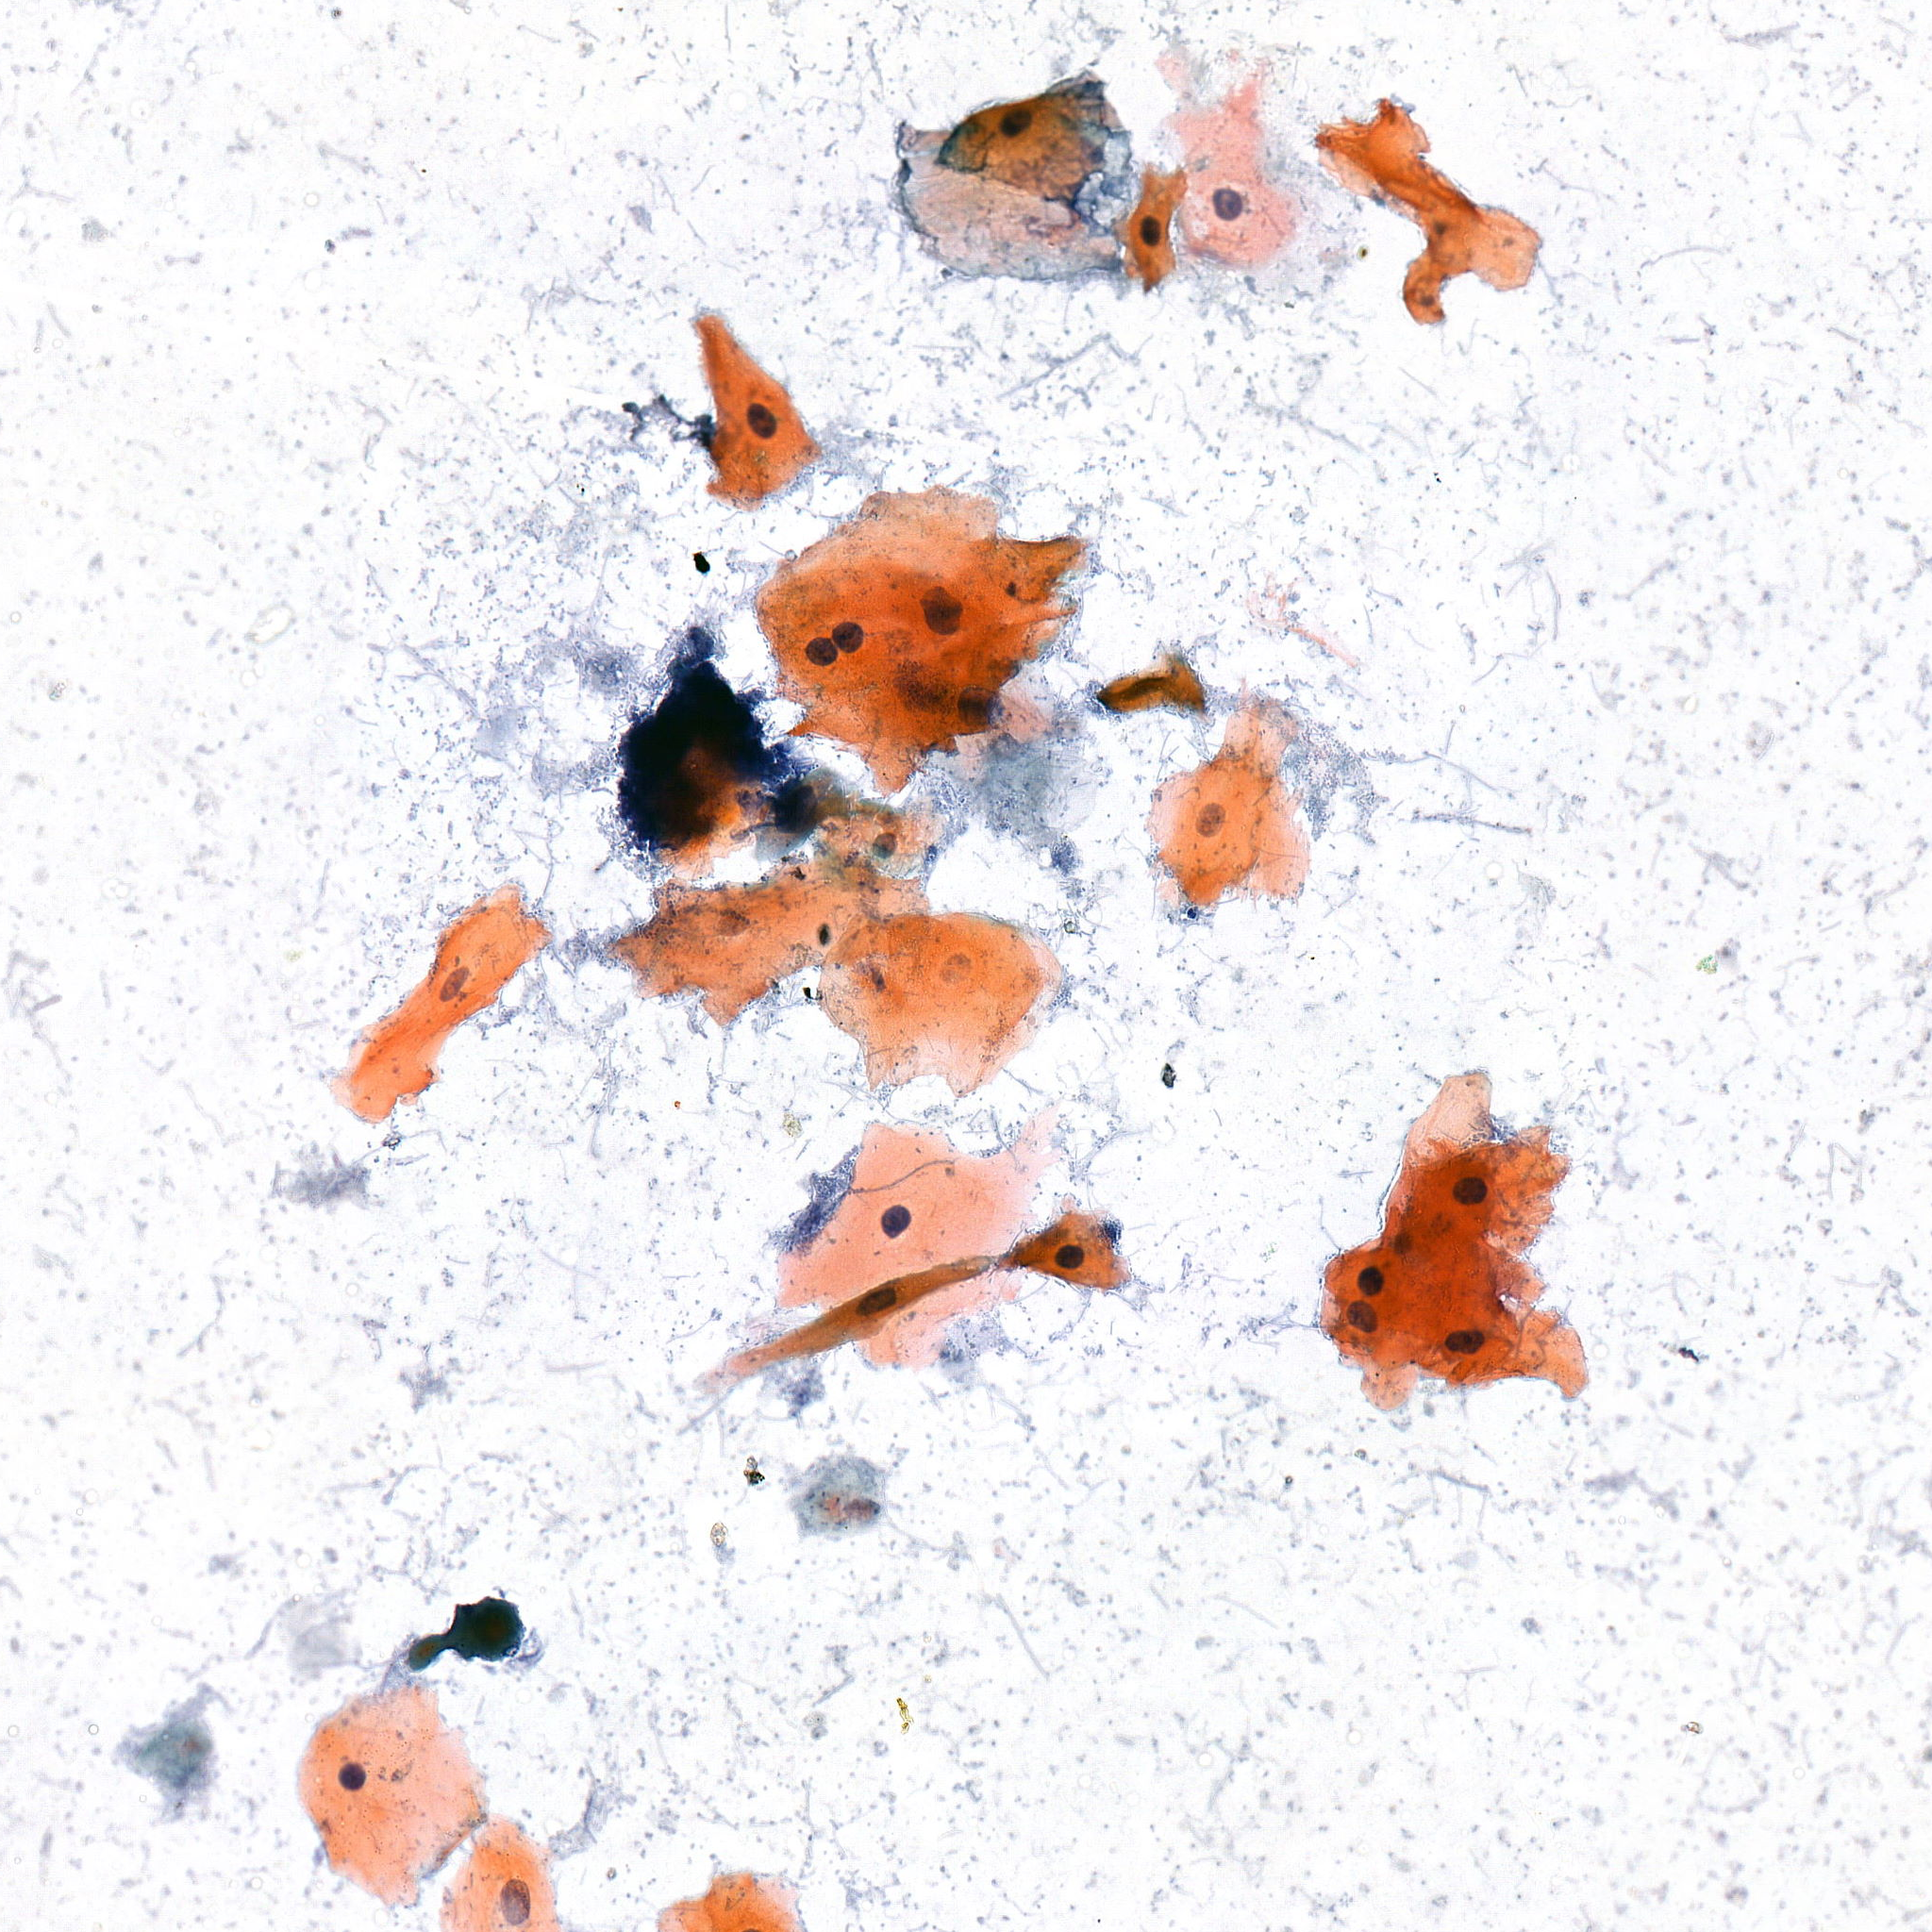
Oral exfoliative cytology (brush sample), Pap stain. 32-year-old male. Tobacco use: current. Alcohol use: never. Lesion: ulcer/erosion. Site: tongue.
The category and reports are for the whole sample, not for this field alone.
Cytological category of the sample: I of IV, normal or benign squamous epithelial cells, no cytological atypia.
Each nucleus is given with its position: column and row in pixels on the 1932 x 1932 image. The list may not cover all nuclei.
Nuclei: column 1016, row 123; column 1227, row 205; column 1151, row 231; column 761, row 421; column 942, row 611; column 848, row 637; column 822, row 651; column 978, row 705; column 1211, row 820; column 885, row 846; column 957, row 969; column 454, row 983; column 1470, row 1191; column 895, row 1222; column 1070, row 1257; column 1371, row 1281; column 876, row 1301; column 1362, row 1316; column 1465, row 1341; column 352, row 1777; column 515, row 1902
First report, for the patient: Normal.
Second report, for this slide: NILM.